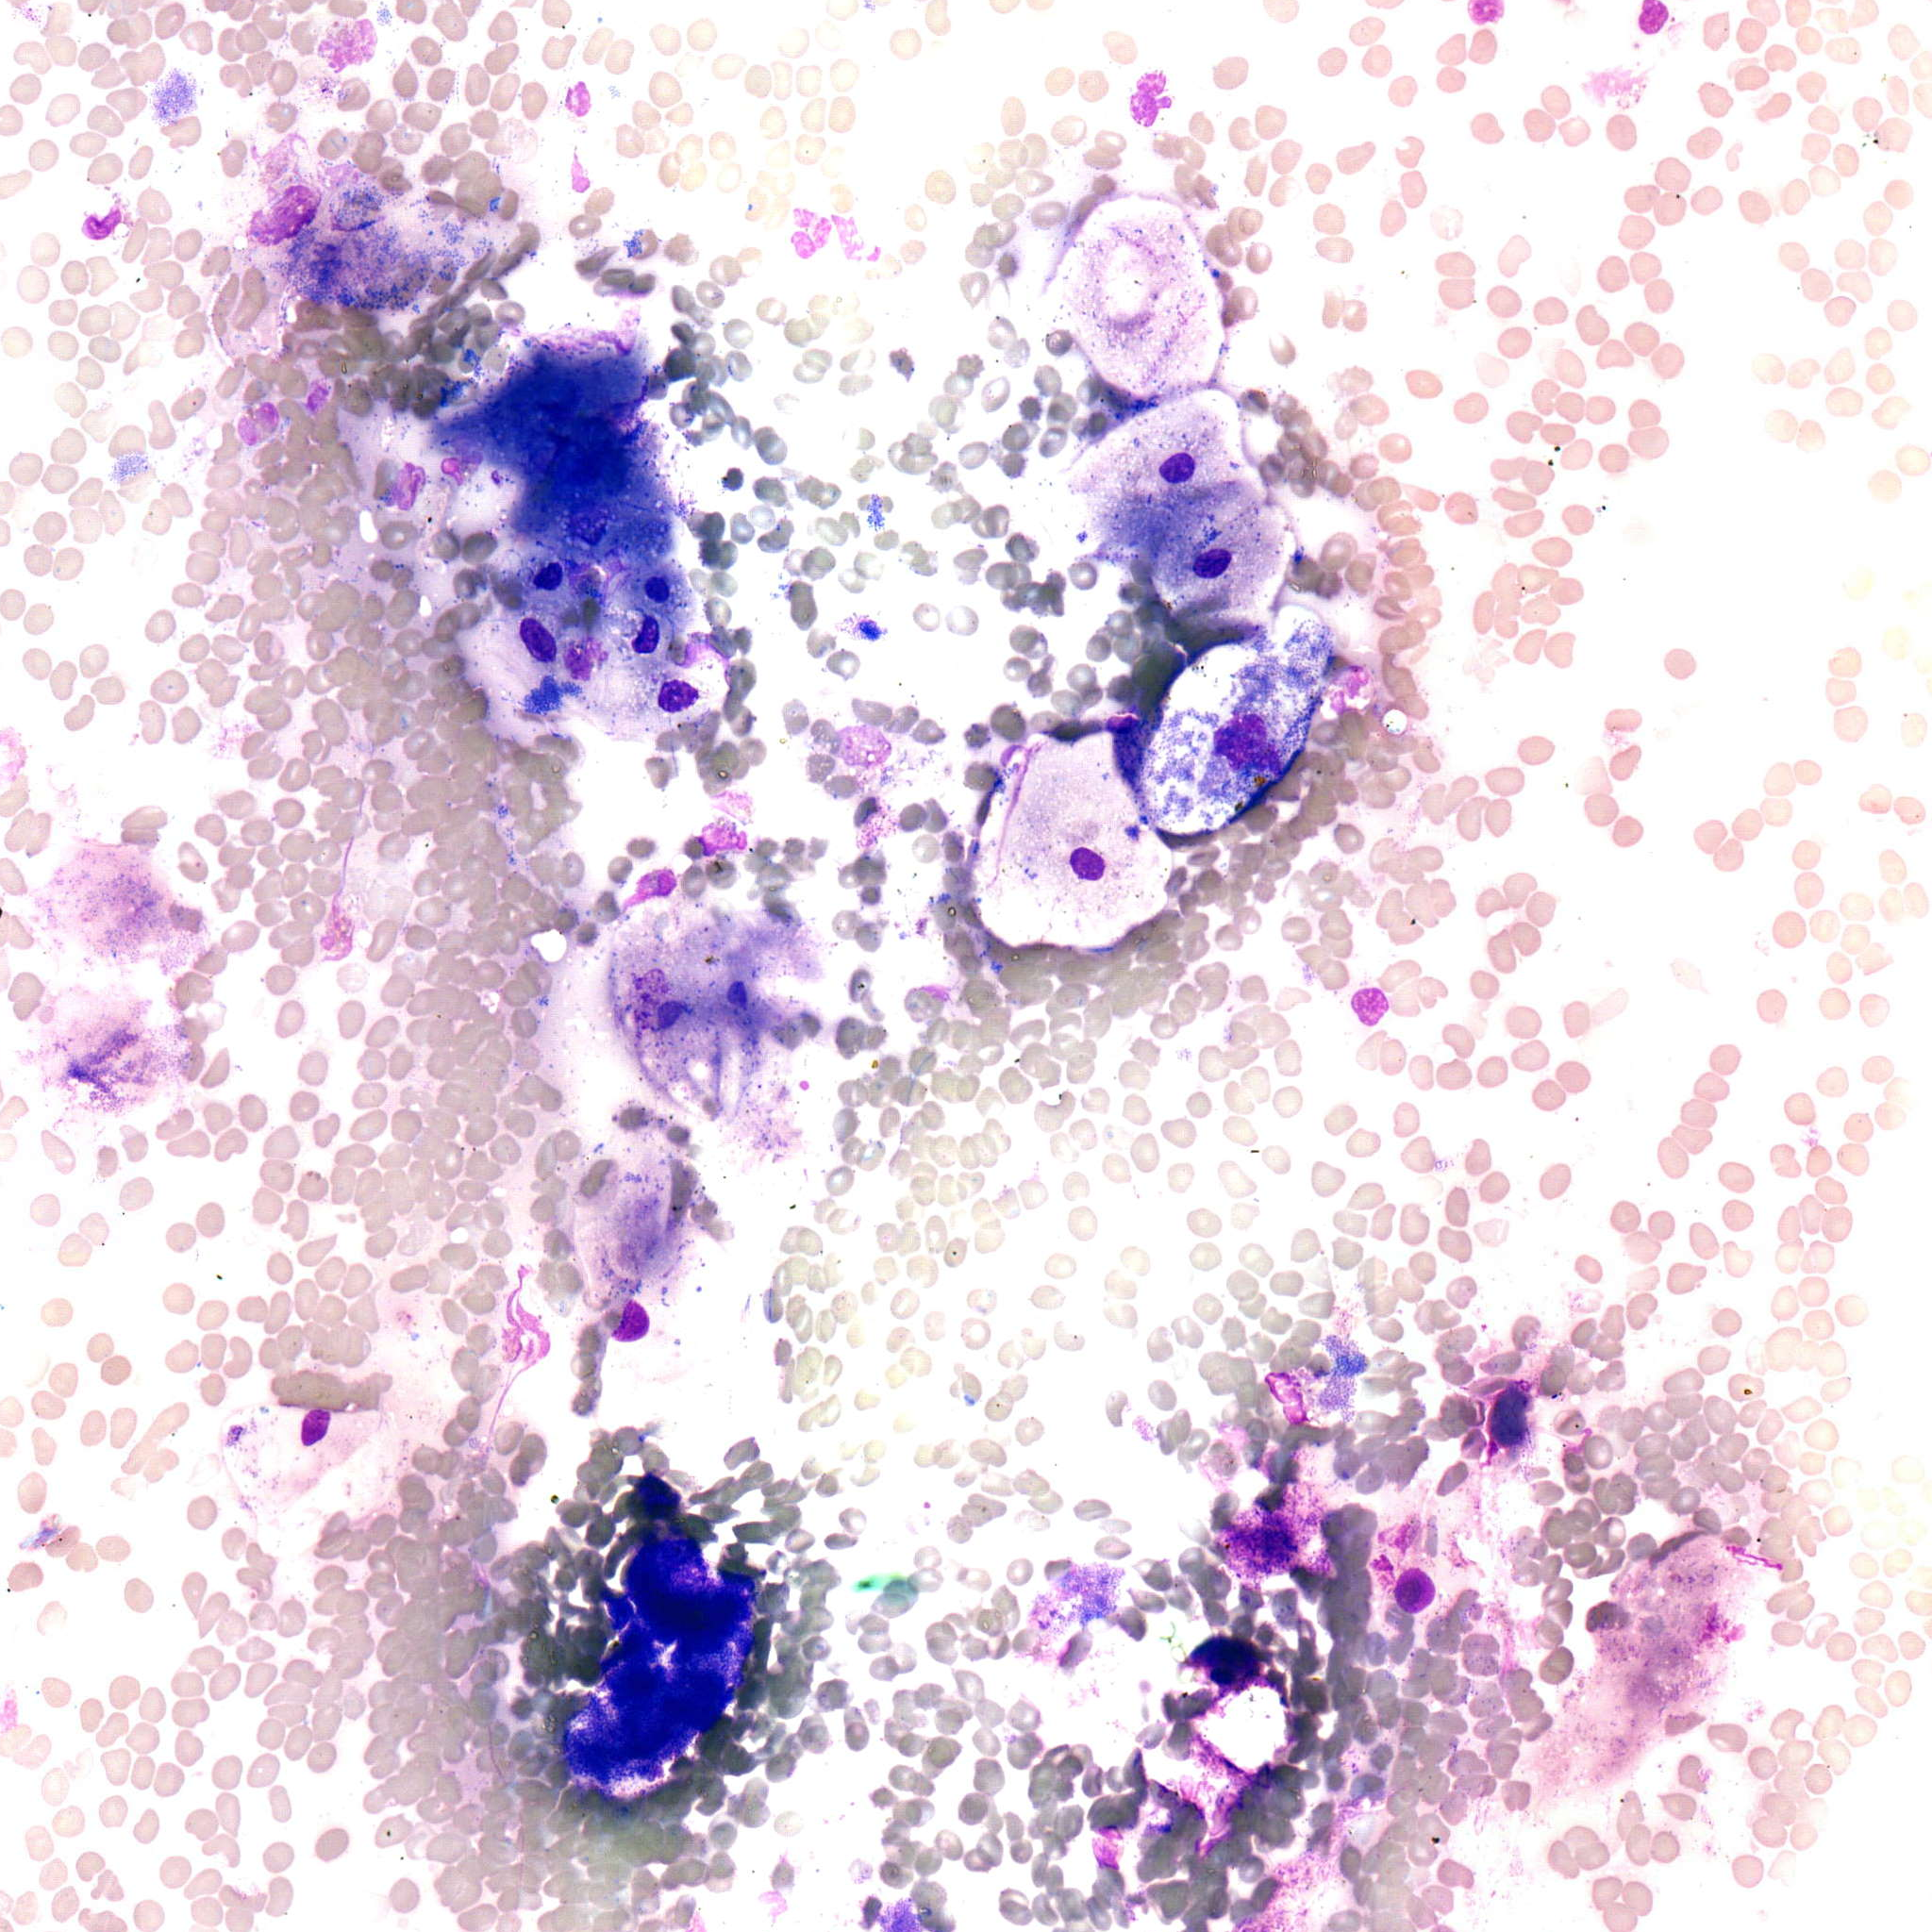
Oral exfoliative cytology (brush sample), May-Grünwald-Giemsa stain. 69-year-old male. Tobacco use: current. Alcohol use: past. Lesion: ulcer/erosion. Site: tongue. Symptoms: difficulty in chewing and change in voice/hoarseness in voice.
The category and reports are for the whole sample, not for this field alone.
Sample category II or III (scale I to IV): mild changes up to atypical or suspicious cells, not definitely malignant.
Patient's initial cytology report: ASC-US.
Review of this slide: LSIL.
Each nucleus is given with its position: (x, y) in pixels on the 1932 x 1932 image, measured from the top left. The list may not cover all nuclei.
Nuclei: (1177, 468); (1212, 563); (657, 589); (538, 640); (677, 696); (1088, 864); (738, 994); (670, 1016)